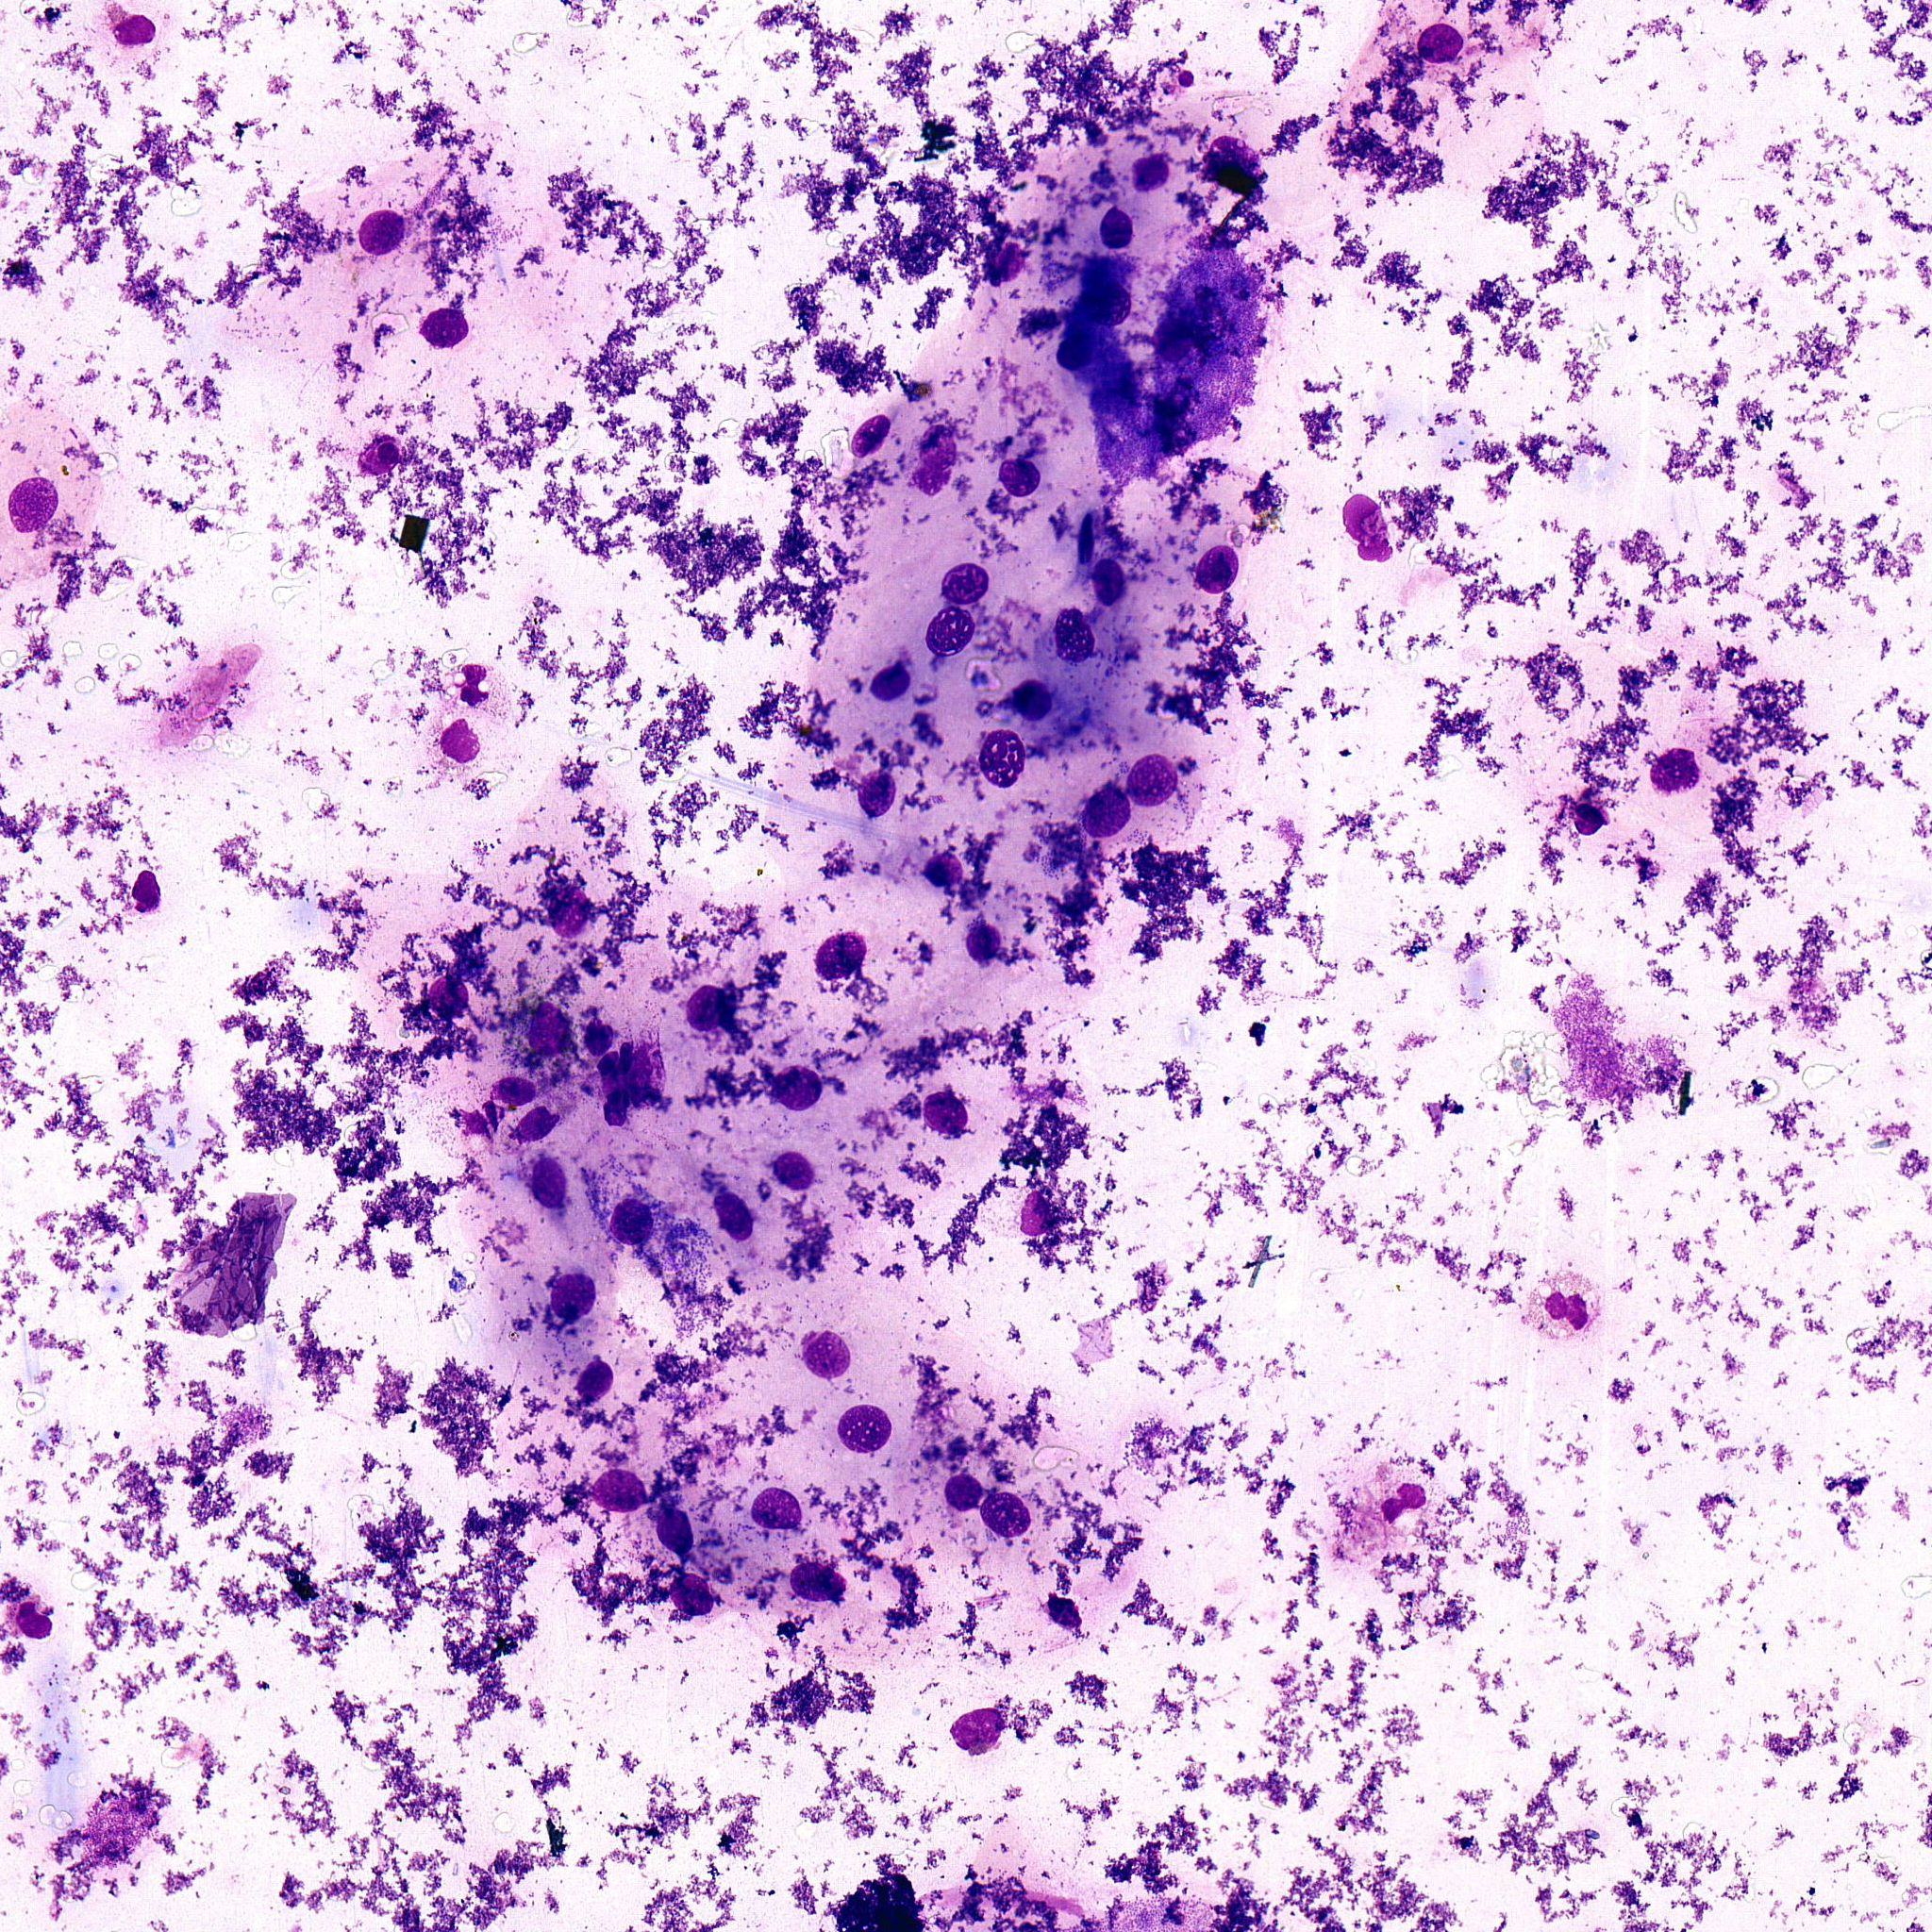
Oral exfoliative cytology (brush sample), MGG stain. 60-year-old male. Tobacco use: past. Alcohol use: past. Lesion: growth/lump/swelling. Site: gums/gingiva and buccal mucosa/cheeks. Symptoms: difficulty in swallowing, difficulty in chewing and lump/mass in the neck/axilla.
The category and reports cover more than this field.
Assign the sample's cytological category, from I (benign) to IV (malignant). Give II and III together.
Category II or III: mild changes up to atypical or suspicious cells, not definitely malignant.
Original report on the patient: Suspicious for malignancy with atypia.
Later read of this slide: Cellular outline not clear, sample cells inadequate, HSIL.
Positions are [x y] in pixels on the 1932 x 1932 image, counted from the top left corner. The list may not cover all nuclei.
Nuclei: [1441 44]; [1151 174]; [1116 228]; [382 233]; [1105 303]; [871 436]; [938 447]; [1020 478]; [33 506]; [1217 570]; [1109 583]; [965 583]; [951 631]; [1075 635]; [891 683]; [1002 758]; [1674 771]; [1152 780]; [877 794]; [1106 811]; [944 869]; [569 911]; [984 944]; [841 955]; [704 1008]; [550 1027]; [797 1089]; [946 1114]; [794 1171]; [549 1184]; [733 1216]; [631 1223]; [573 1296]; [825 1354]; [595 1381]; [864 1429]; [619 1491]; [965 1492]; [776 1508]; [1005 1513]; [675 1532]; [818 1582]; [692 1595]